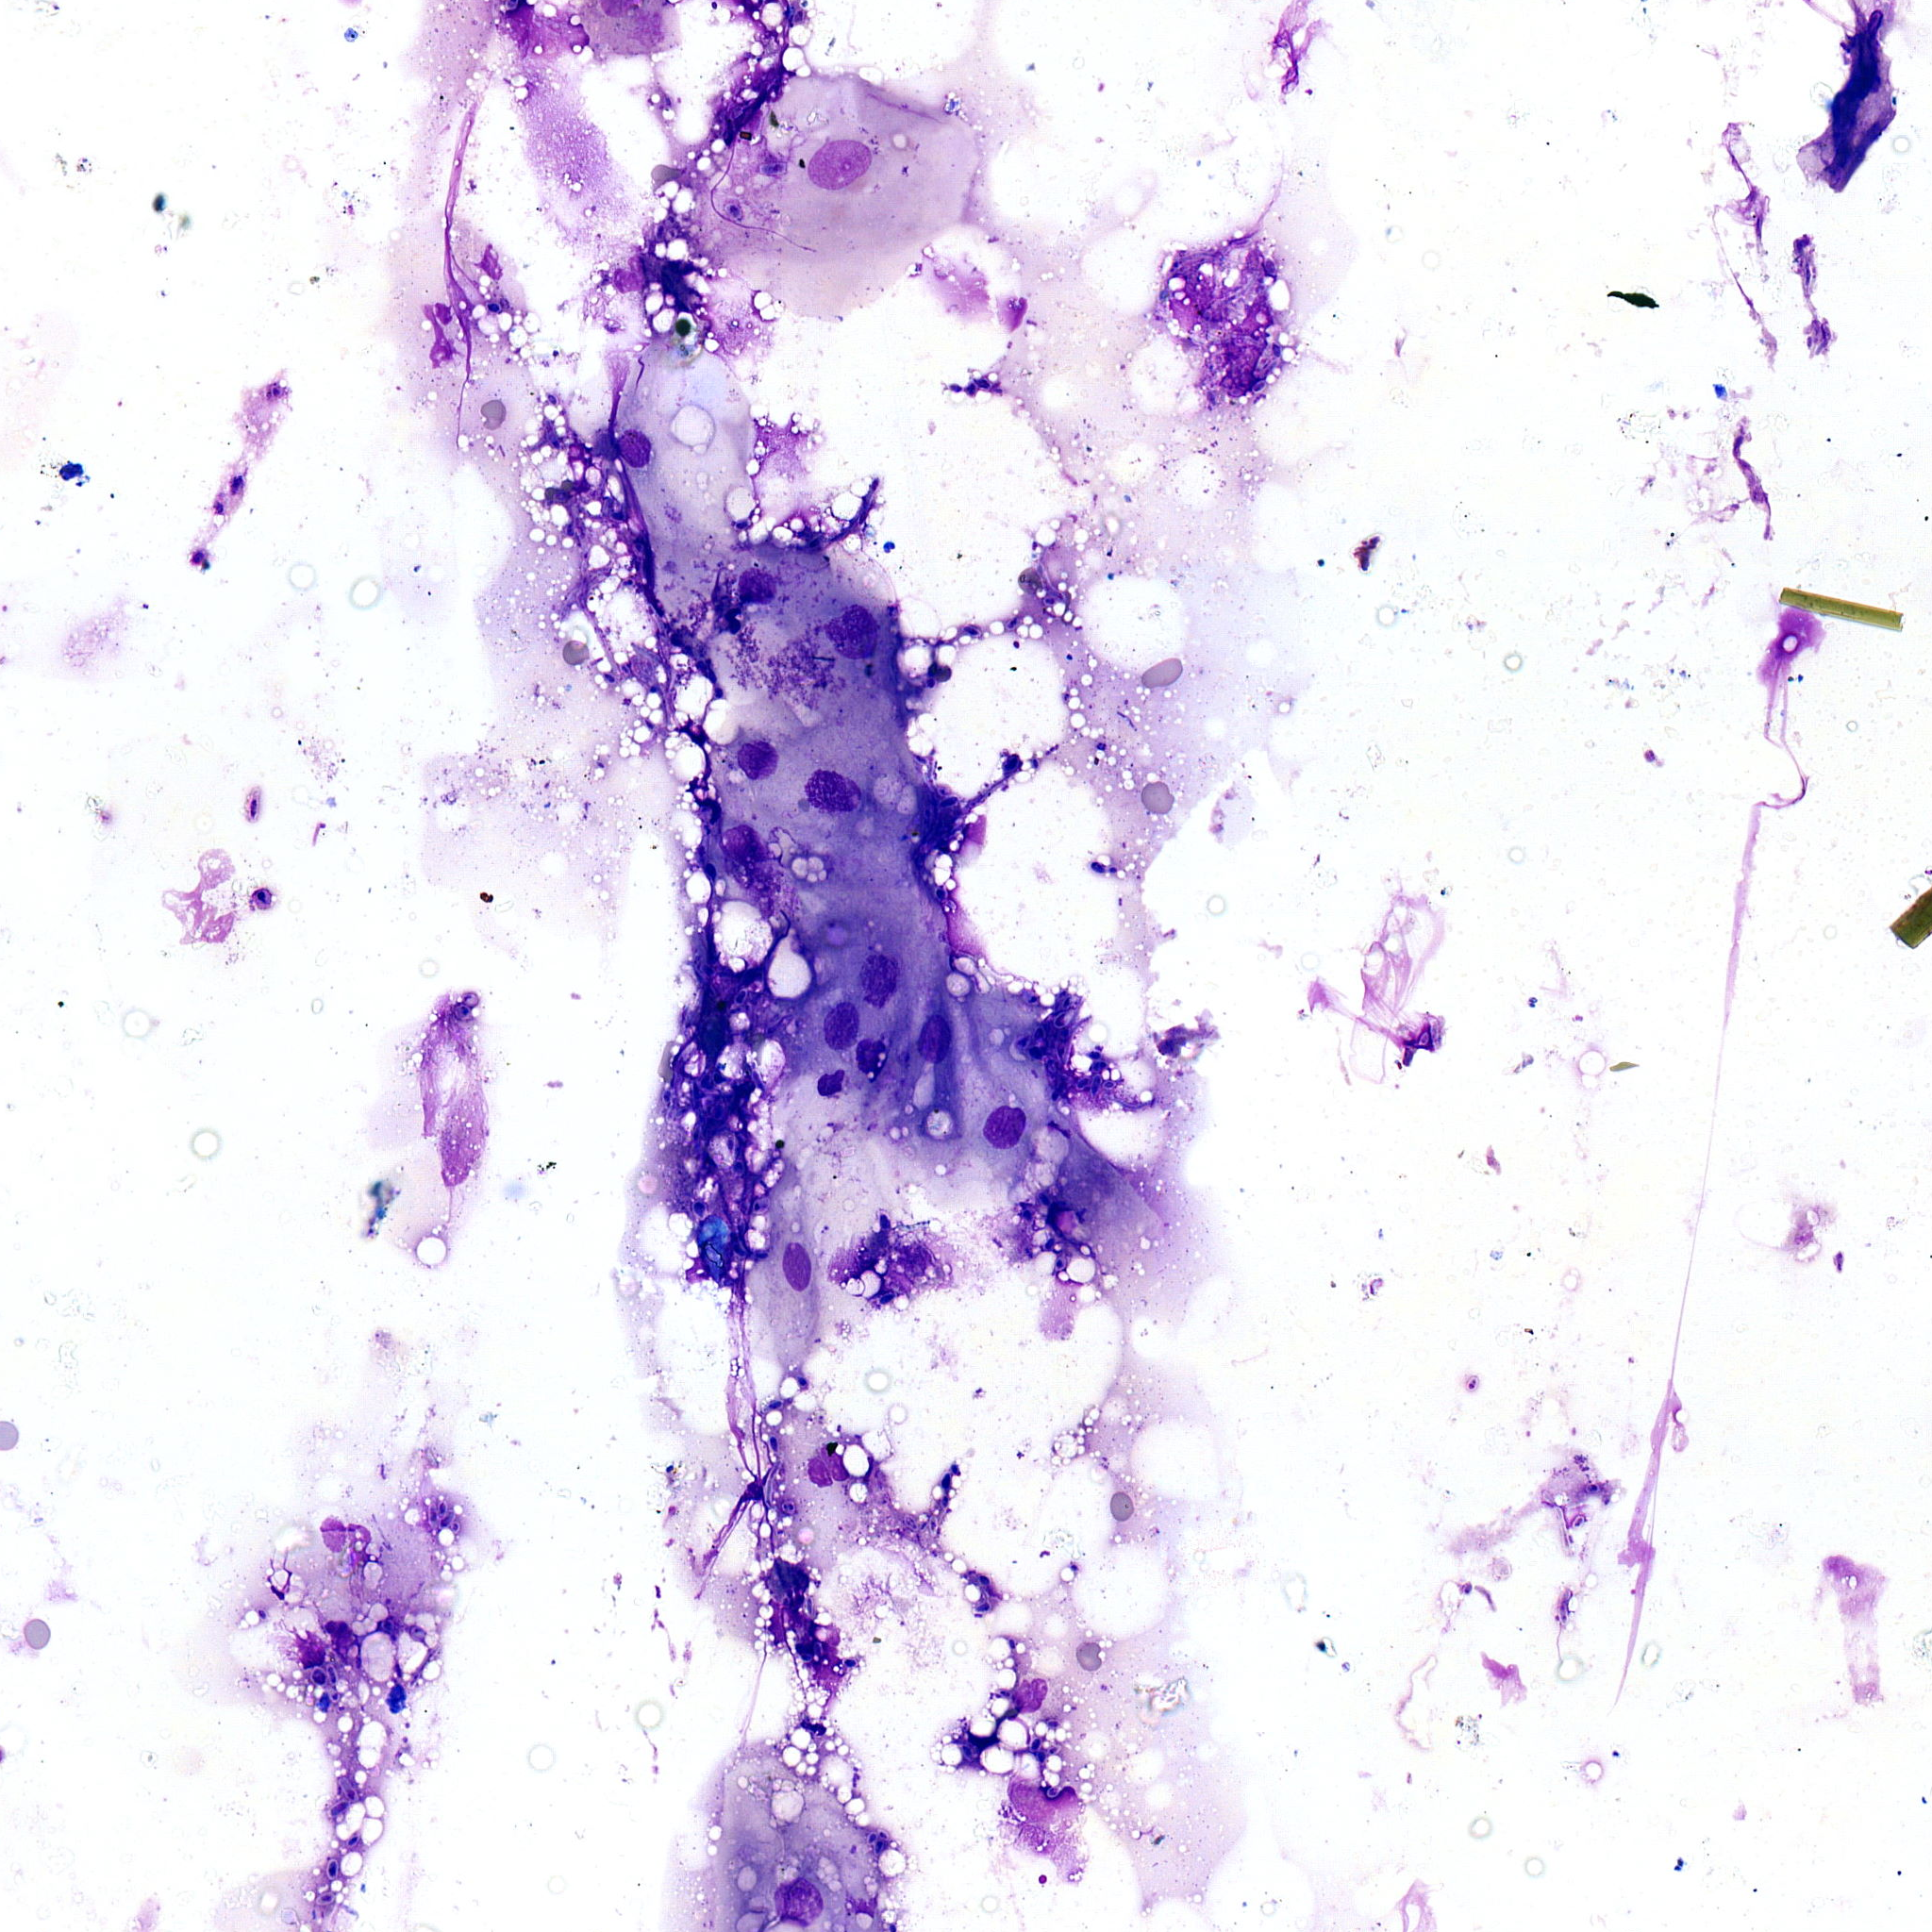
Brush smear from the mouth, MGG stain.
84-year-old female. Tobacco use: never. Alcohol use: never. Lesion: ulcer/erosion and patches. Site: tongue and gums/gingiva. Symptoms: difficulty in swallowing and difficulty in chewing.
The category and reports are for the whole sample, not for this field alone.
The sample was graded category II or III on a scale from I to IV: changes from mild to suspicious, short of a definite malignant diagnosis.
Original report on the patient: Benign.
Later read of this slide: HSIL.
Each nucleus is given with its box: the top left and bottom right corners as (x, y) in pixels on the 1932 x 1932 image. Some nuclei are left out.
Nuclei: (597, 0), (640, 17); (806, 140), (872, 190); (616, 429), (652, 468); (737, 567), (776, 605); (824, 605), (879, 659); (736, 741), (777, 778); (805, 769), (861, 812); (858, 957), (897, 1000); (824, 1001), (858, 1049); (916, 1012), (952, 1062); (856, 1040), (884, 1073); (983, 1106), (1026, 1148); (781, 1242), (811, 1291); (807, 1458), (832, 1488); (319, 1518), (345, 1551); (1014, 1677), (1047, 1712); (773, 1880), (823, 1926)